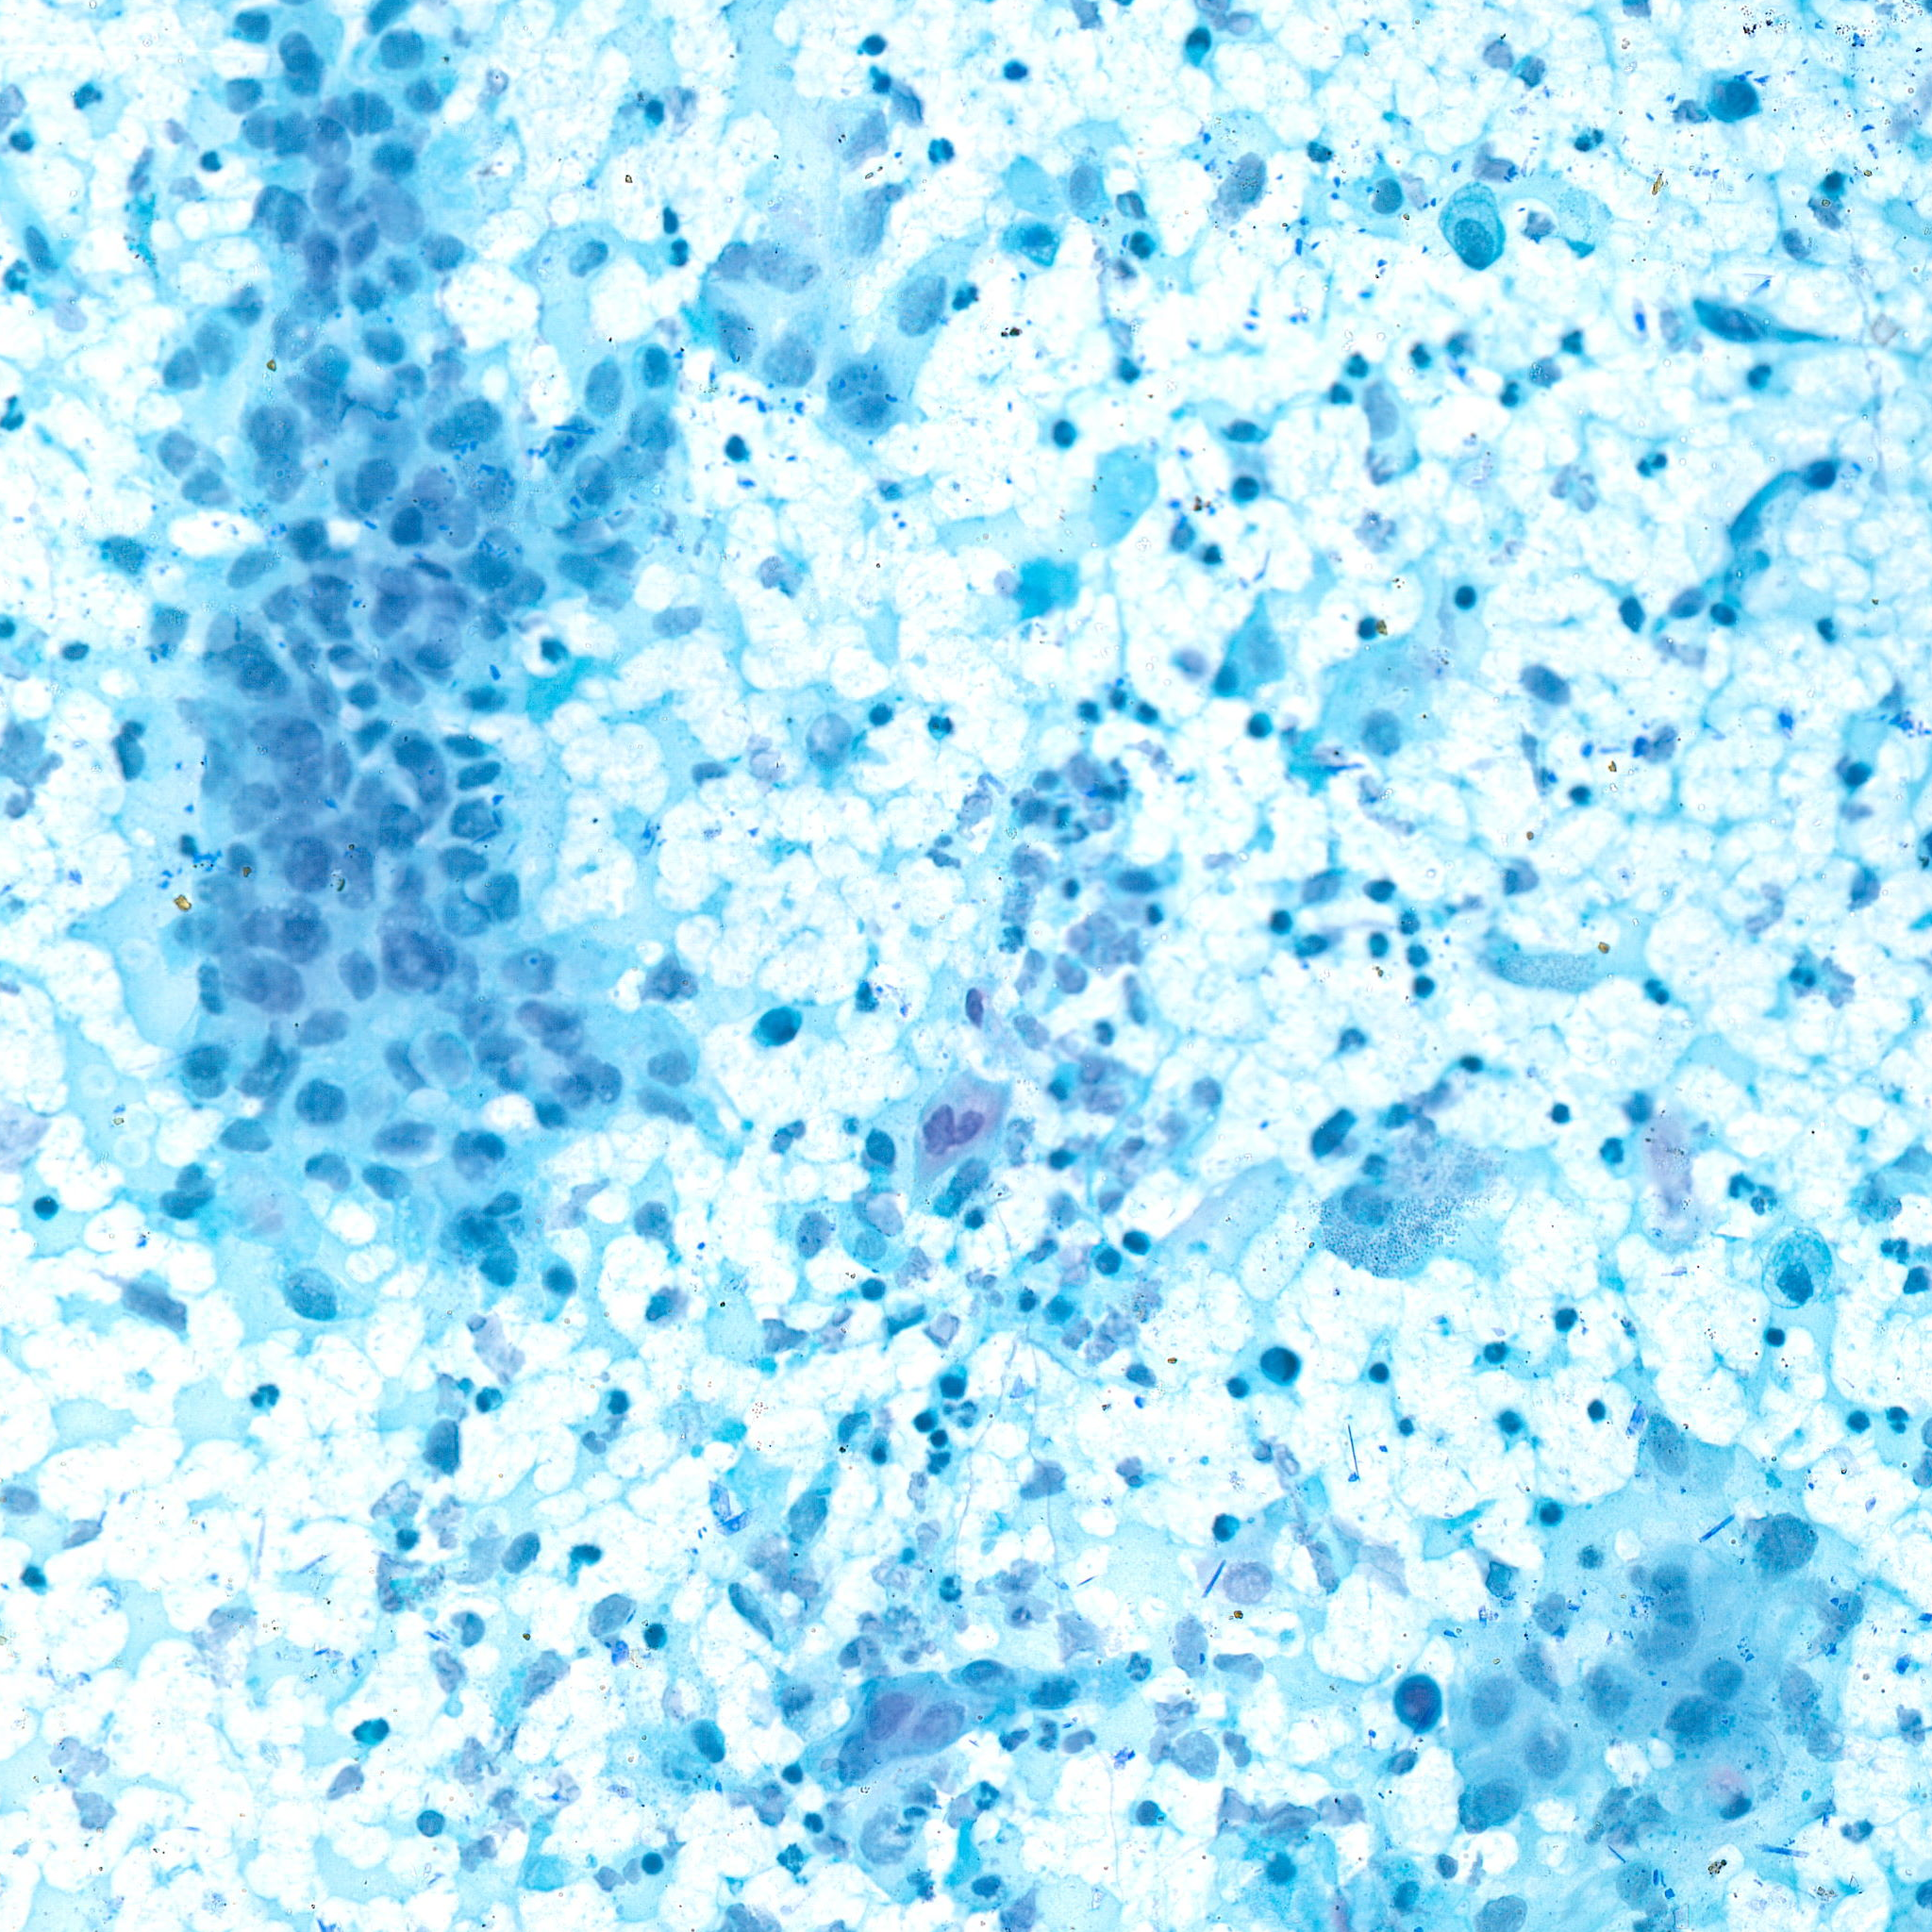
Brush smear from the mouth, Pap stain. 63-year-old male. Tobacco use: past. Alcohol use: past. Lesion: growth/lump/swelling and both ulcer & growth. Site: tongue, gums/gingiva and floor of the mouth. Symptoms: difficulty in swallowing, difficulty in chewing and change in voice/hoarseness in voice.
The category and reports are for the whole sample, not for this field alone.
Sample category IV (scale I to IV): malignant cells.
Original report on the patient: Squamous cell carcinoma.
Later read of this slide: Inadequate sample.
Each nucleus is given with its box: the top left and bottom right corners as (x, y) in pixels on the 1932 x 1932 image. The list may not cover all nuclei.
Nuclei: (380, 31), (425, 69); (279, 33), (311, 72); (284, 53), (324, 95); (411, 82), (440, 108); (330, 95), (393, 135); (245, 107), (280, 148); (278, 110), (308, 155); (312, 117), (352, 168); (375, 144), (414, 180); (312, 165), (357, 227); (365, 181), (425, 248); (253, 188), (306, 245); (347, 225), (376, 267); (425, 235), (464, 272); (303, 233), (339, 293); (386, 257), (421, 299); (353, 276), (383, 315); (274, 291), (322, 362); (365, 329), (403, 366); (308, 347), (349, 386); (289, 375), (350, 430); (430, 393), (502, 450); (249, 407), (303, 464); (254, 464), (303, 504); (356, 460), (398, 513); (471, 467), (515, 509); (415, 467), (456, 513); (439, 498), (479, 546); (390, 505), (423, 547); (293, 516), (327, 558); (464, 553), (516, 590); (373, 569), (420, 637); (265, 587), (302, 623); (308, 575), (351, 637); (417, 618), (465, 669); (328, 643), (369, 671); (222, 647), (281, 692); (379, 659), (424, 708); (350, 681), (380, 708); (354, 719), (391, 754); (258, 716), (320, 759); (443, 734), (486, 757); (392, 733), (447, 801); (332, 744), (349, 794); (455, 762), (503, 790); (235, 786), (279, 833); (451, 799), (491, 837); (380, 805), (422, 854); (441, 849), (489, 878); (286, 838), (332, 895); (342, 849), (374, 907); (445, 886), (490, 938); (239, 903), (330, 960); (383, 932), (447, 998); (341, 952), (375, 999); (232, 958), (304, 1012); (521, 1004), (585, 1053); (300, 1014), (346, 1045); (180, 1046), (231, 1075); (236, 1039), (288, 1094); (650, 1052), (691, 1084); (573, 1054), (623, 1101); (557, 1076), (595, 1106); (296, 1081), (347, 1126); (955, 1110), (988, 1143); (924, 1106), (956, 1156); (222, 1121), (274, 1153); (375, 1124), (437, 1156); (451, 1132), (506, 1176); (305, 1153), (351, 1191); (363, 1165), (410, 1200); (1755, 1517), (1817, 1579); (1703, 1663), (1742, 1698); (1581, 1666), (1629, 1719); (1474, 1673), (1517, 1730); (1394, 1674), (1441, 1736); (868, 1693), (914, 1738); (1665, 1698), (1727, 1743); (917, 1702), (966, 1750); (1462, 1782), (1524, 1836); (1265, 1855), (1293, 1881); (1619, 1861), (1651, 1902); (1393, 1880), (1419, 1913); (1477, 1896), (1527, 1932)